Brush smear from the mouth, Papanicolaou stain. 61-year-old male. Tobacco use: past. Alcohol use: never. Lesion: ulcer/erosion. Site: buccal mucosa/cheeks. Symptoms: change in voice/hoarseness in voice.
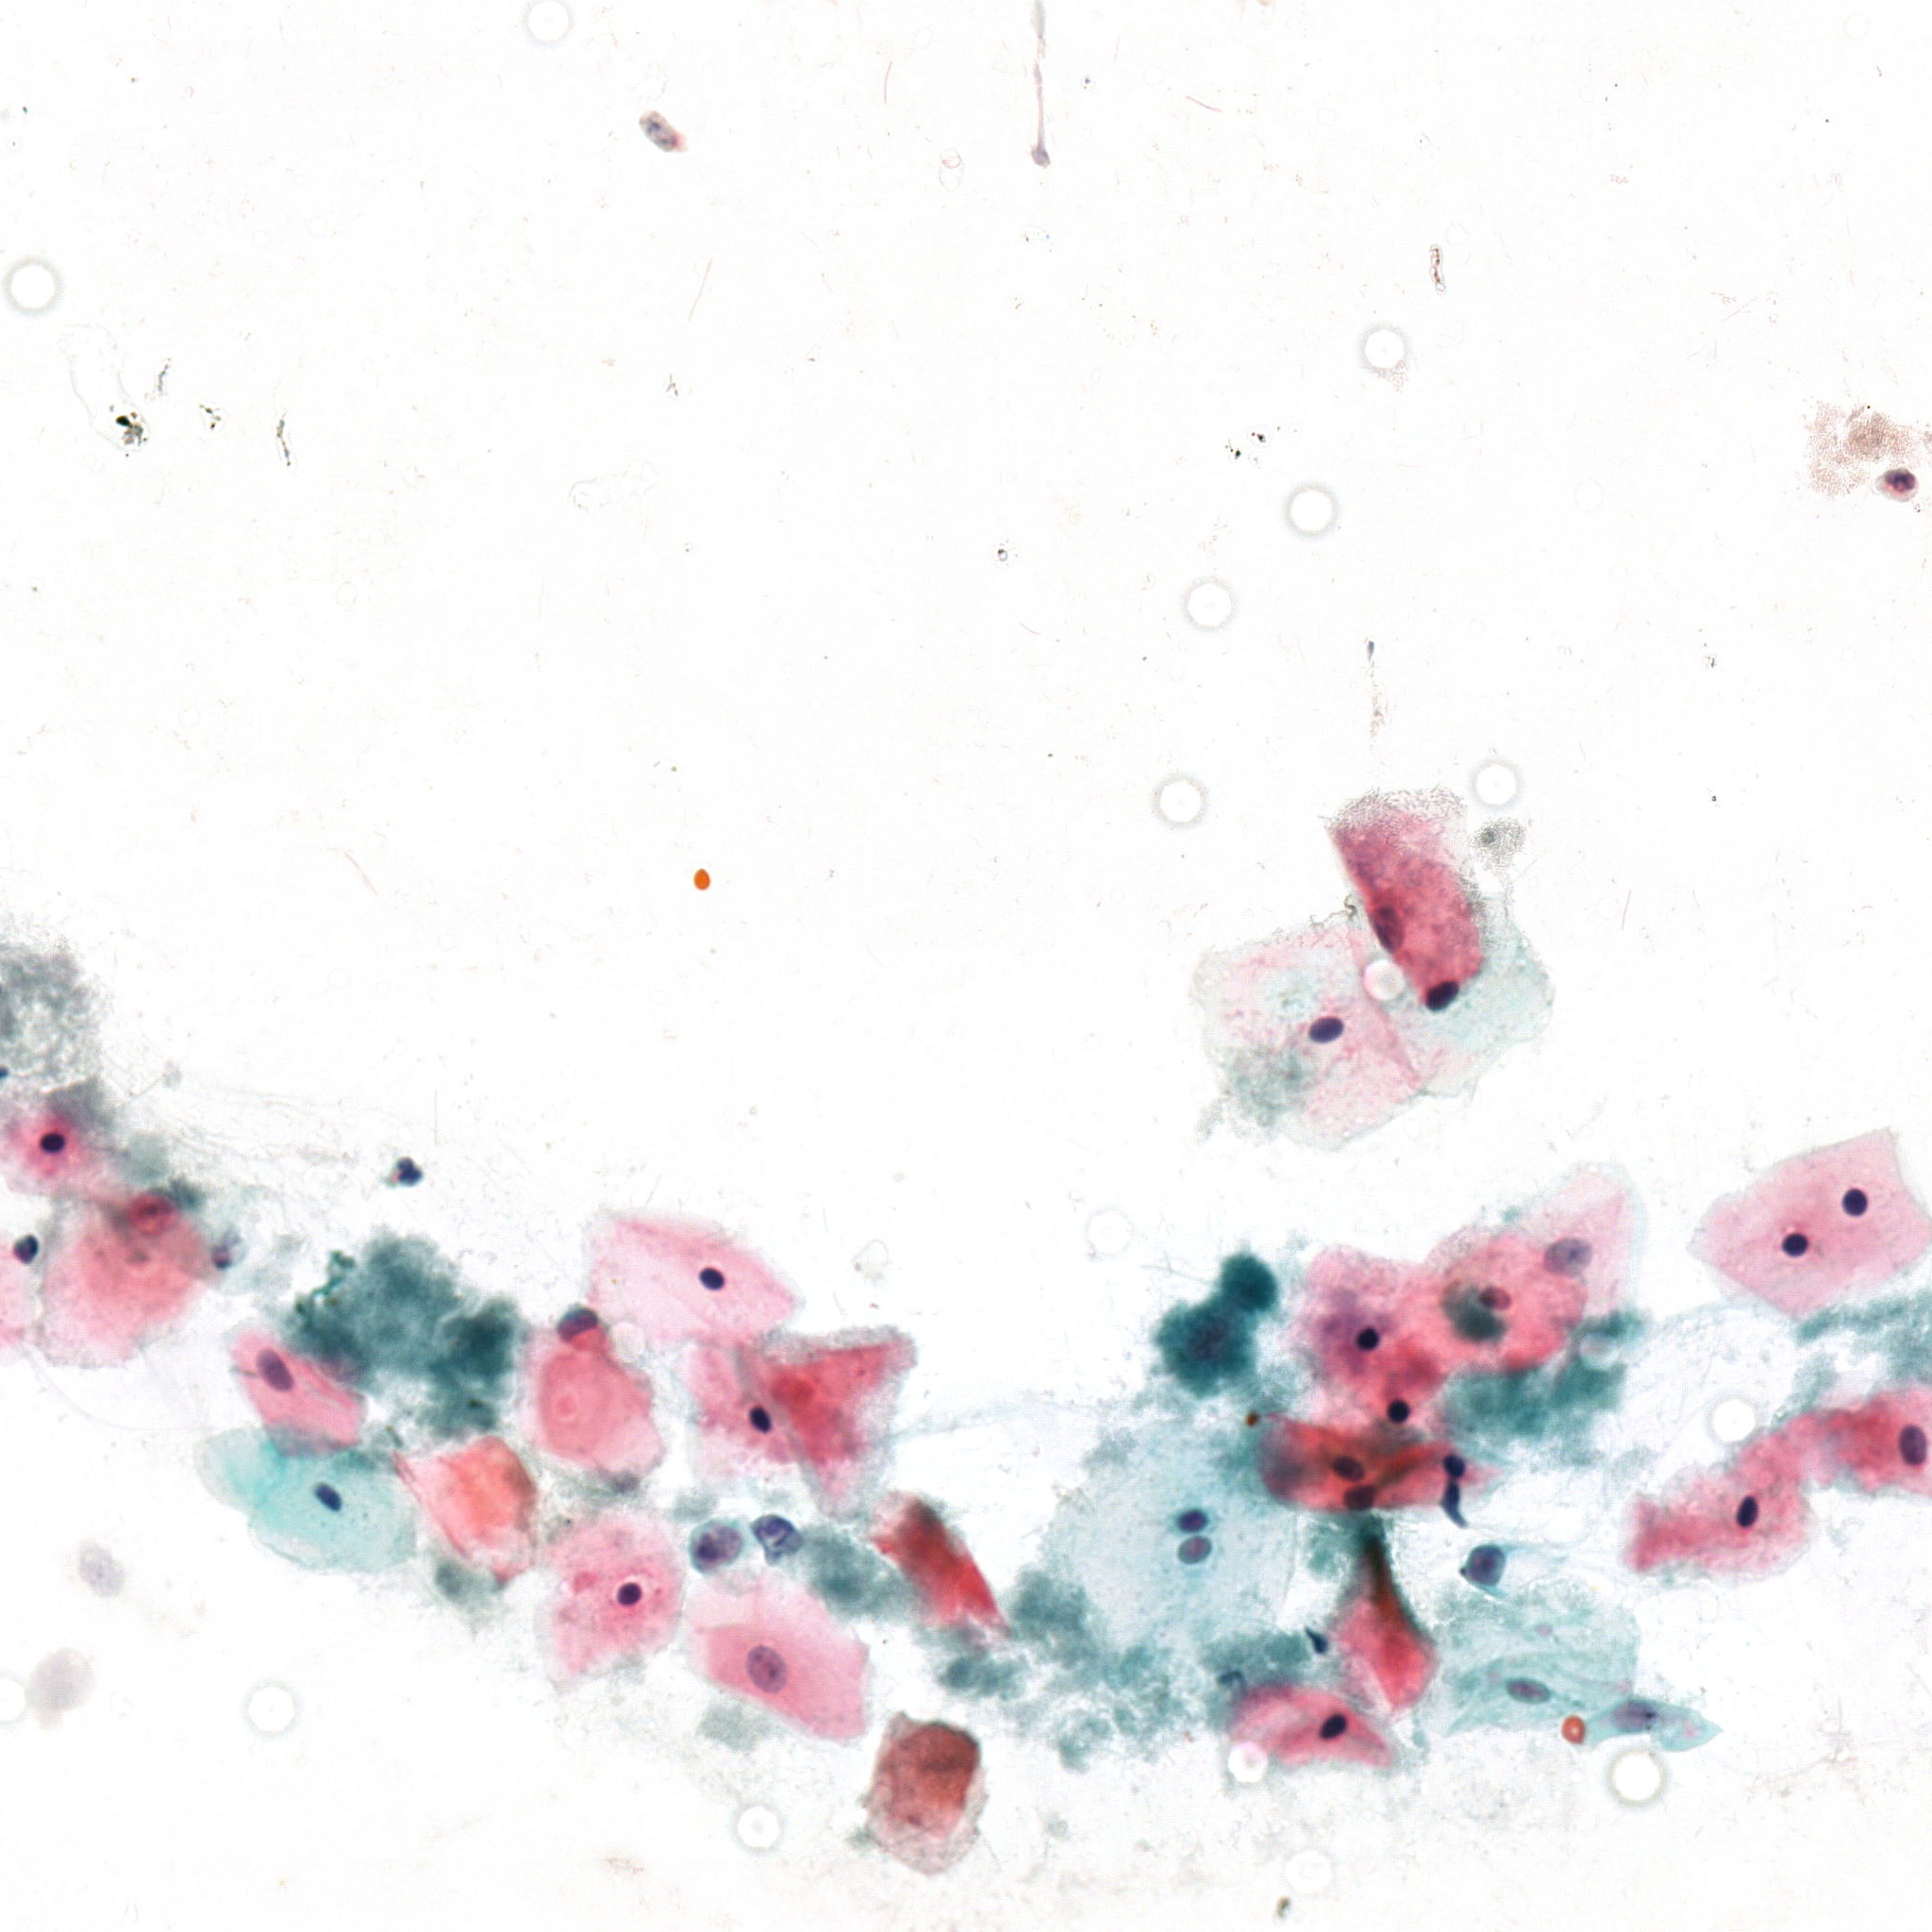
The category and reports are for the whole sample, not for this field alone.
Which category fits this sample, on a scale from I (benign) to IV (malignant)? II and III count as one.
Category II or III: changes from mild to suspicious, short of a definite malignant diagnosis.
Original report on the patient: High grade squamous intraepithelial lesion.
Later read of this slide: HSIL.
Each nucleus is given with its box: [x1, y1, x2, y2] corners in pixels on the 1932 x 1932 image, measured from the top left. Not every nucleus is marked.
Nuclei: [1425, 983, 1457, 1011]; [1309, 1017, 1345, 1044]; [40, 1131, 67, 1156]; [1841, 1188, 1868, 1218]; [1781, 1233, 1808, 1257]; [13, 1235, 38, 1262]; [1546, 1239, 1591, 1276]; [699, 1267, 725, 1290]; [1479, 1286, 1511, 1310]; [1358, 1330, 1378, 1350]; [256, 1347, 291, 1391]; [1387, 1401, 1407, 1421]; [750, 1406, 773, 1432]; [1900, 1424, 1927, 1465]; [1444, 1455, 1466, 1478]; [1333, 1457, 1365, 1481]; [314, 1482, 342, 1511]; [1735, 1495, 1758, 1528]; [1176, 1510, 1207, 1532]; [697, 1525, 743, 1568]; [1174, 1536, 1211, 1564]; [615, 1582, 642, 1607]; [745, 1645, 788, 1693]; [1507, 1678, 1551, 1703]; [1610, 1705, 1657, 1729]; [1320, 1713, 1346, 1739]